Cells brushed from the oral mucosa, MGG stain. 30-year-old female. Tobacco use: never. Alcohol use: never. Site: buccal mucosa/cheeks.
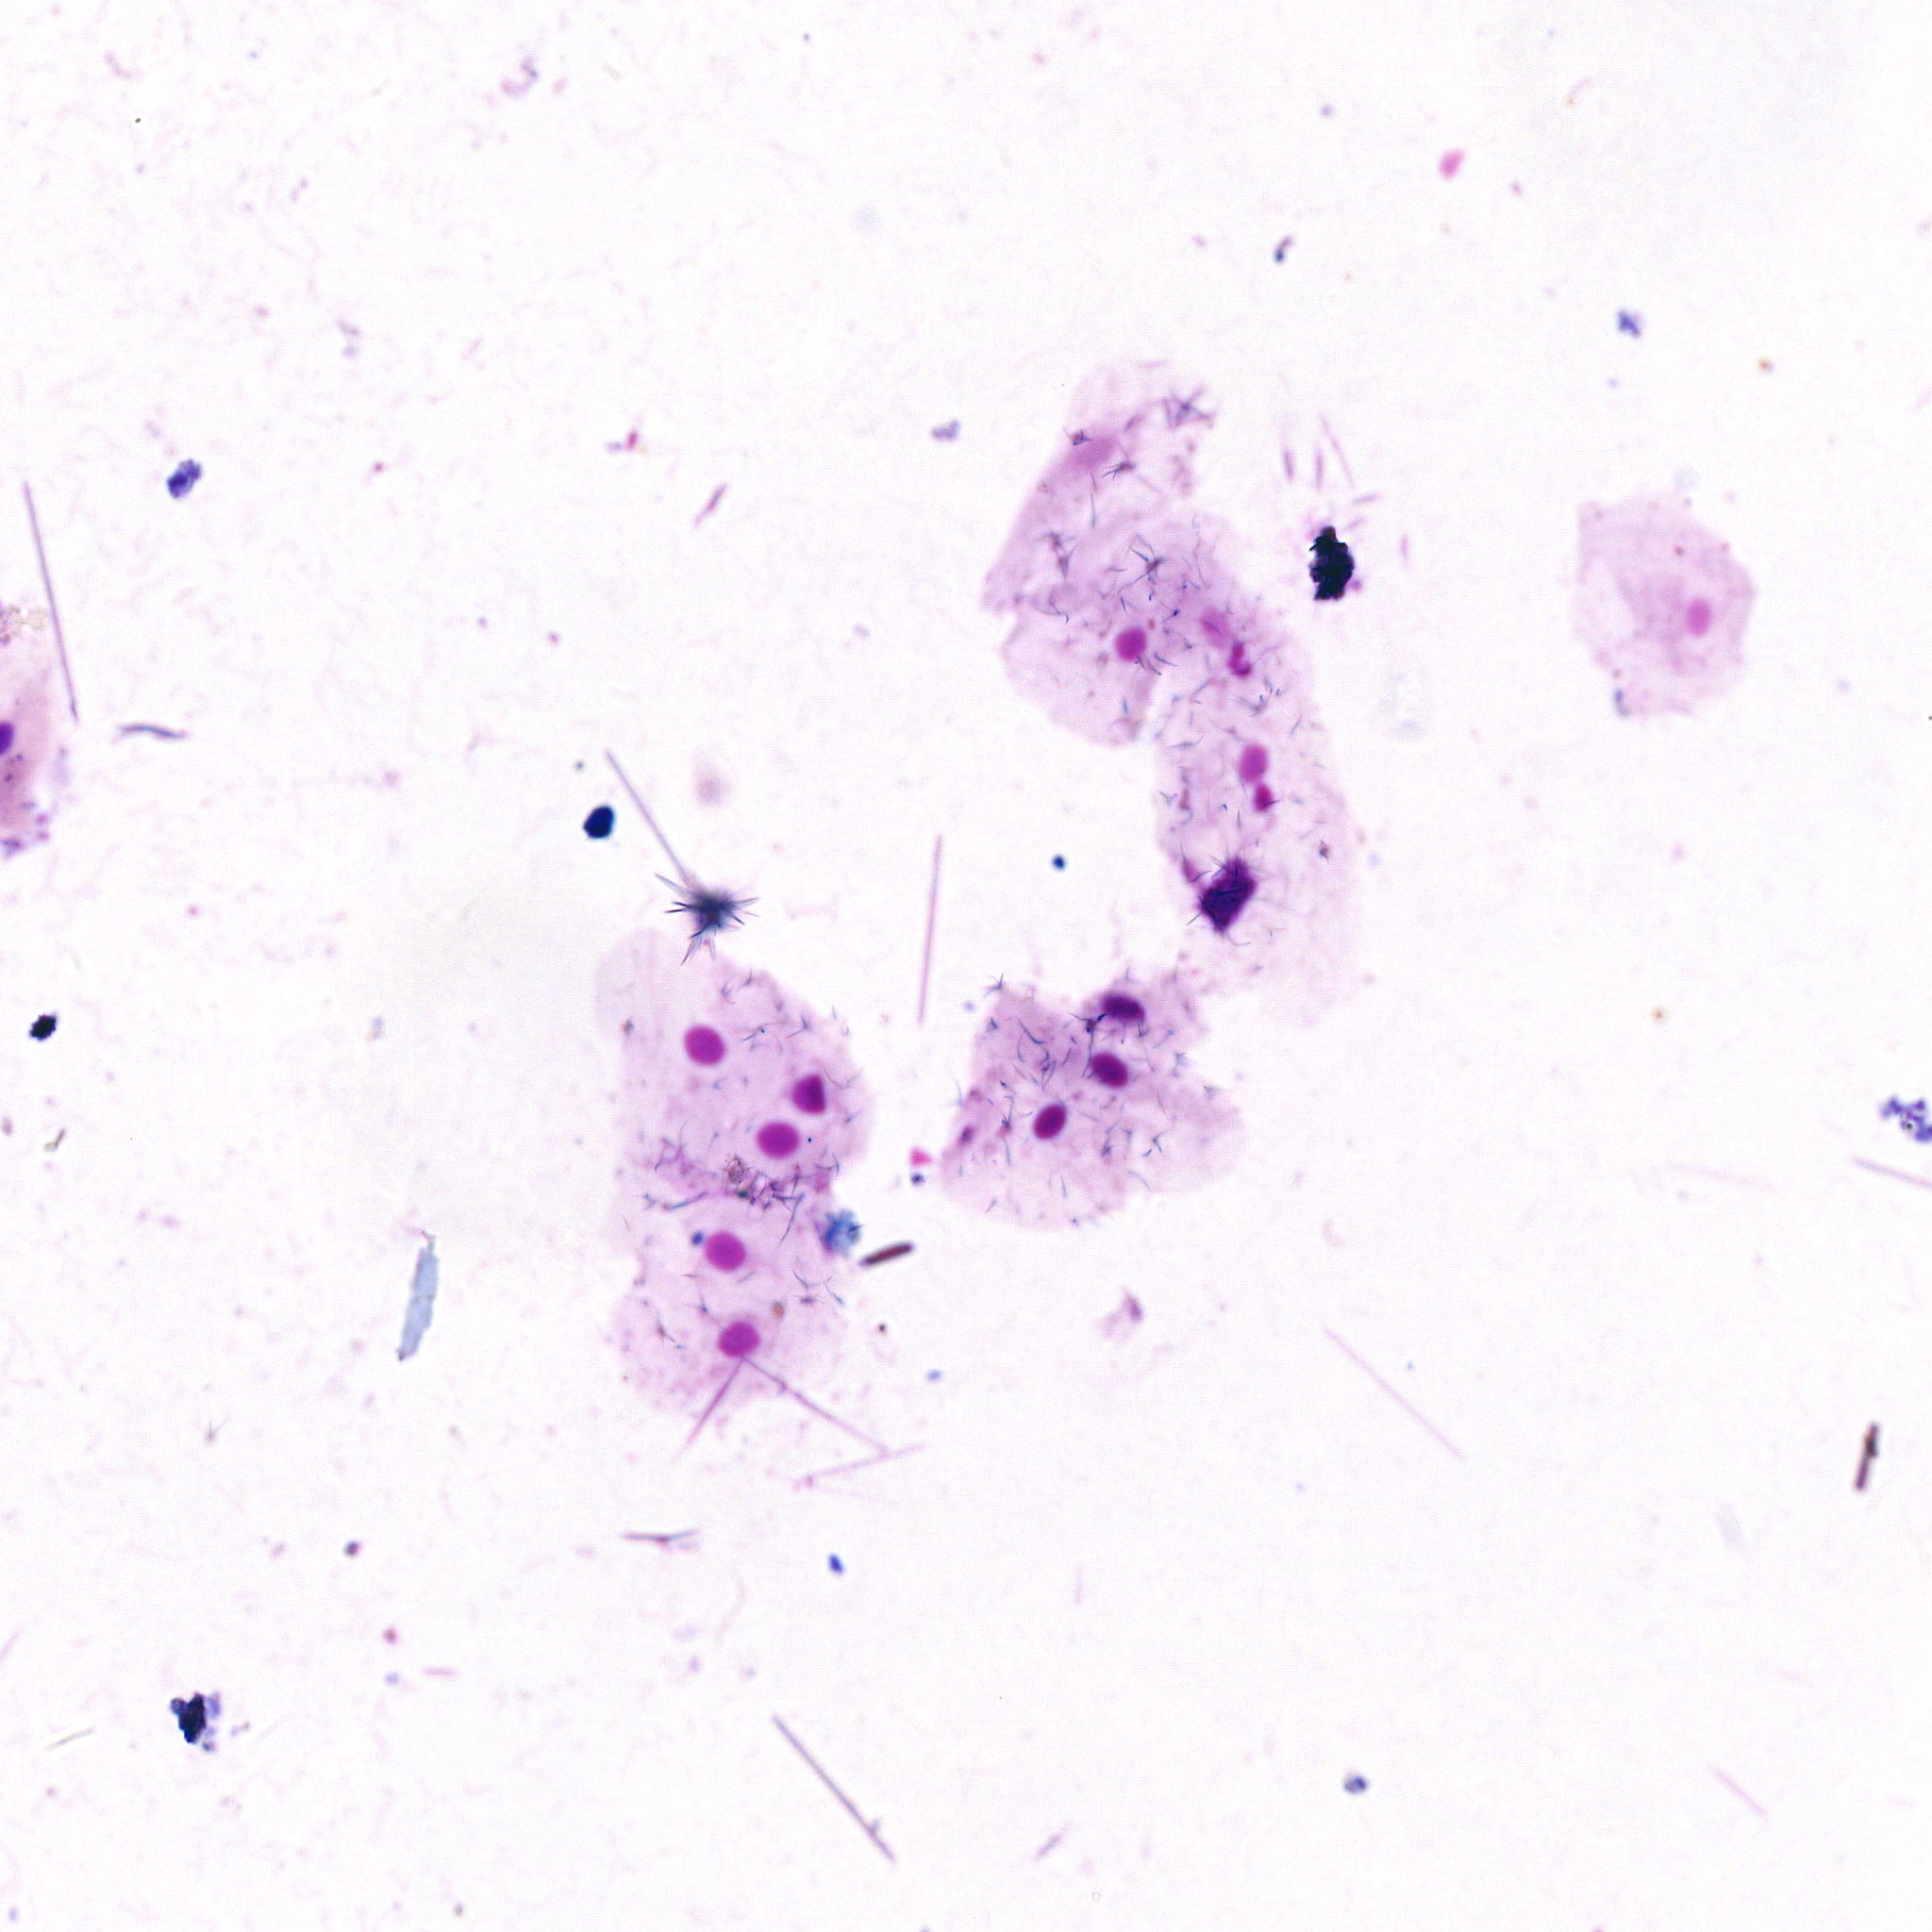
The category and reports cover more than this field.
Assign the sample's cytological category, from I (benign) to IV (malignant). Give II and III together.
Category I: normal or benign squamous epithelial cells, no cytological atypia.
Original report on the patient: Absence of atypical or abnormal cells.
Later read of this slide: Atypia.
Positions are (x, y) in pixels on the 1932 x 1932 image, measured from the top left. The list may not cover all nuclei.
Nuclei: (1699, 617); (1216, 629); (1132, 644); (7, 738); (1255, 764); (1123, 1007); (703, 1046); (1111, 1071); (809, 1095); (1049, 1124); (777, 1141); (725, 1252); (739, 1339)